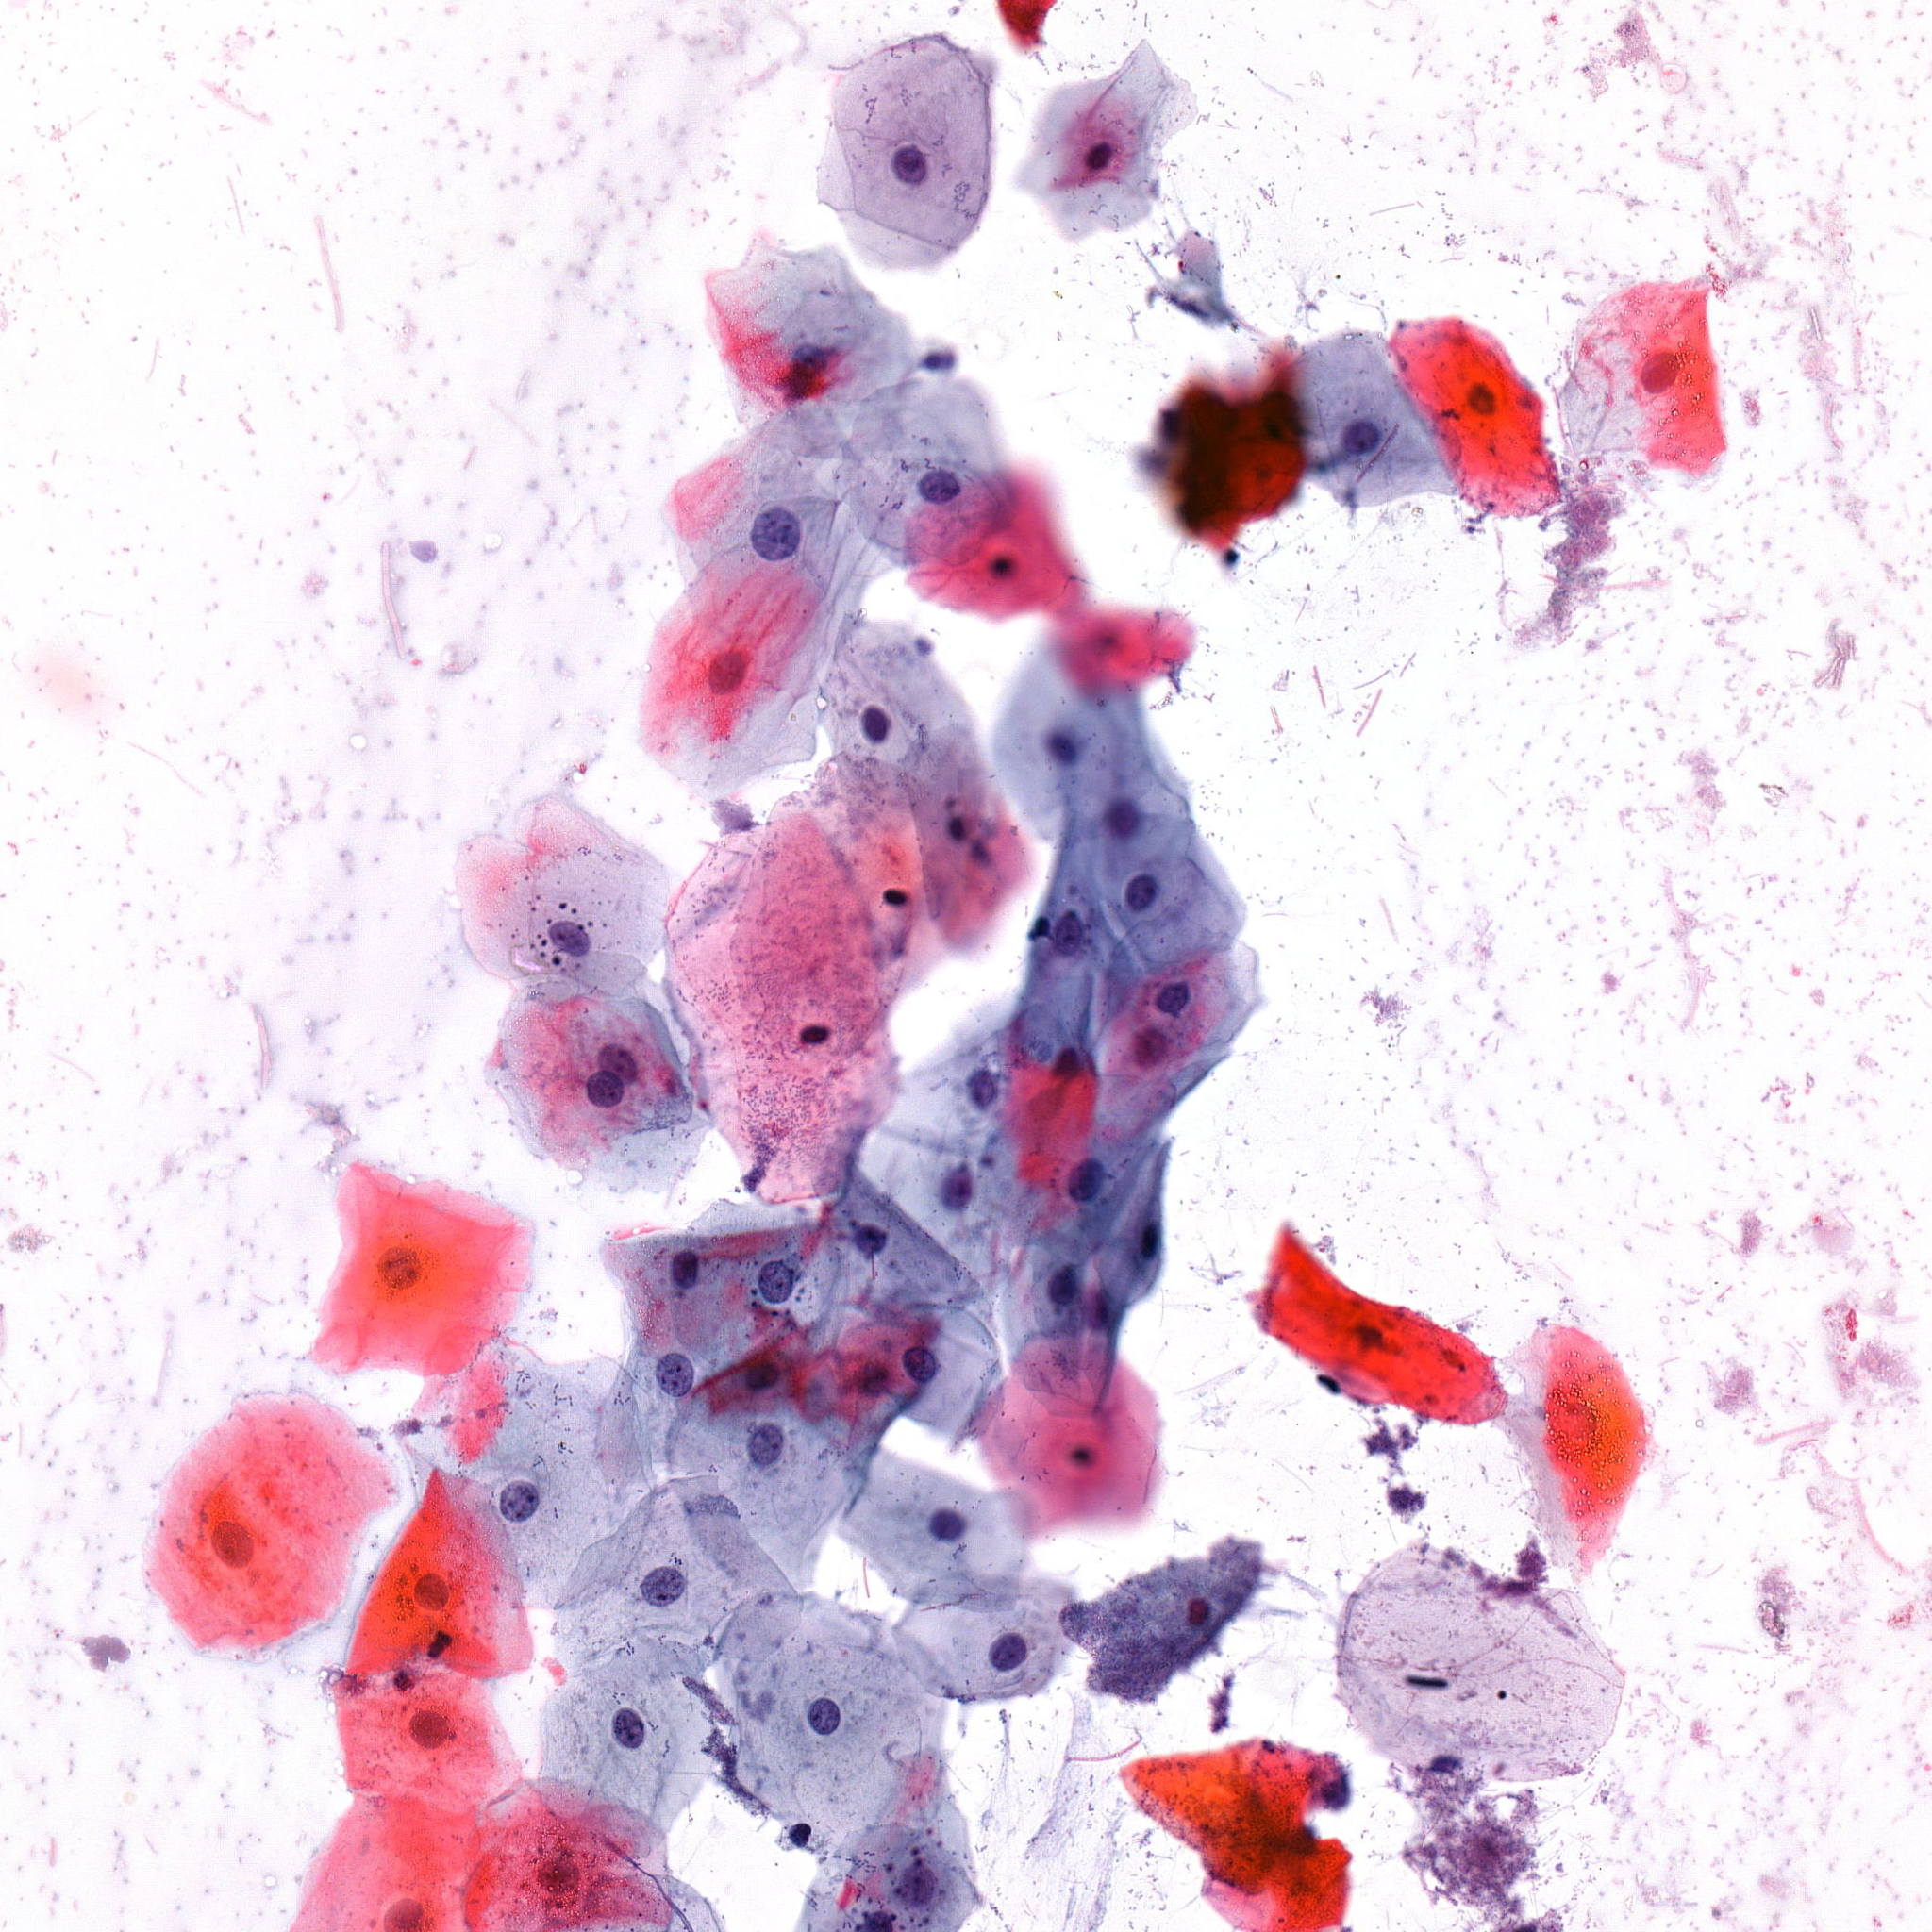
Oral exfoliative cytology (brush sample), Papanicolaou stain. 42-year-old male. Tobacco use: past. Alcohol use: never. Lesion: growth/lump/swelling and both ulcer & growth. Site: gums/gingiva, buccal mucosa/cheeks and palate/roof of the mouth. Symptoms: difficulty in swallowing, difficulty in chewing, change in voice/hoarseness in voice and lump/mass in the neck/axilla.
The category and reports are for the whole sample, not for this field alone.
Cytological category of the sample: II or III of IV, changes from mild to suspicious, short of a definite malignant diagnosis.
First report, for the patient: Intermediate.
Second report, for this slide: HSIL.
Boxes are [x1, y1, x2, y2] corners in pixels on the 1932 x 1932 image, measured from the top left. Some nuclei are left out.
Nuclei: [1085, 142, 1112, 171]; [890, 144, 927, 186]; [1640, 352, 1679, 395]; [1466, 382, 1495, 415]; [1341, 423, 1381, 453]; [919, 470, 960, 505]; [750, 508, 799, 563]; [990, 558, 1014, 576]; [711, 651, 748, 695]; [865, 707, 889, 742]; [1049, 734, 1078, 763]; [1106, 801, 1141, 842]; [948, 819, 964, 839]; [1124, 874, 1158, 909]; [884, 891, 905, 904]; [1052, 910, 1082, 956]; [547, 921, 590, 957]; [1158, 982, 1188, 1014]; [802, 1028, 827, 1041]; [1132, 1029, 1166, 1073]; [1051, 1046, 1080, 1077]; [598, 1044, 637, 1085]; [969, 1072, 995, 1103]; [588, 1071, 624, 1108]; [1069, 1159, 1103, 1200]; [941, 1165, 975, 1210]; [853, 1224, 890, 1255]; [1140, 1223, 1159, 1257]; [377, 1246, 423, 1289]; [671, 1251, 698, 1291]; [759, 1262, 795, 1304]; [1048, 1263, 1077, 1304]; [904, 1347, 938, 1381]; [657, 1354, 693, 1396]; [748, 1423, 784, 1465]; [1073, 1447, 1091, 1463]; [499, 1481, 539, 1521]; [931, 1509, 967, 1541]; [212, 1522, 254, 1570]; [641, 1567, 687, 1606]; [414, 1574, 448, 1609]; [1189, 1599, 1211, 1624]; [991, 1631, 1027, 1672]; [808, 1697, 841, 1737]; [611, 1708, 644, 1749]; [409, 1711, 450, 1748]; [539, 1859, 580, 1894]; [898, 1860, 935, 1908]; [386, 1900, 421, 1932]; [855, 1910, 895, 1932]